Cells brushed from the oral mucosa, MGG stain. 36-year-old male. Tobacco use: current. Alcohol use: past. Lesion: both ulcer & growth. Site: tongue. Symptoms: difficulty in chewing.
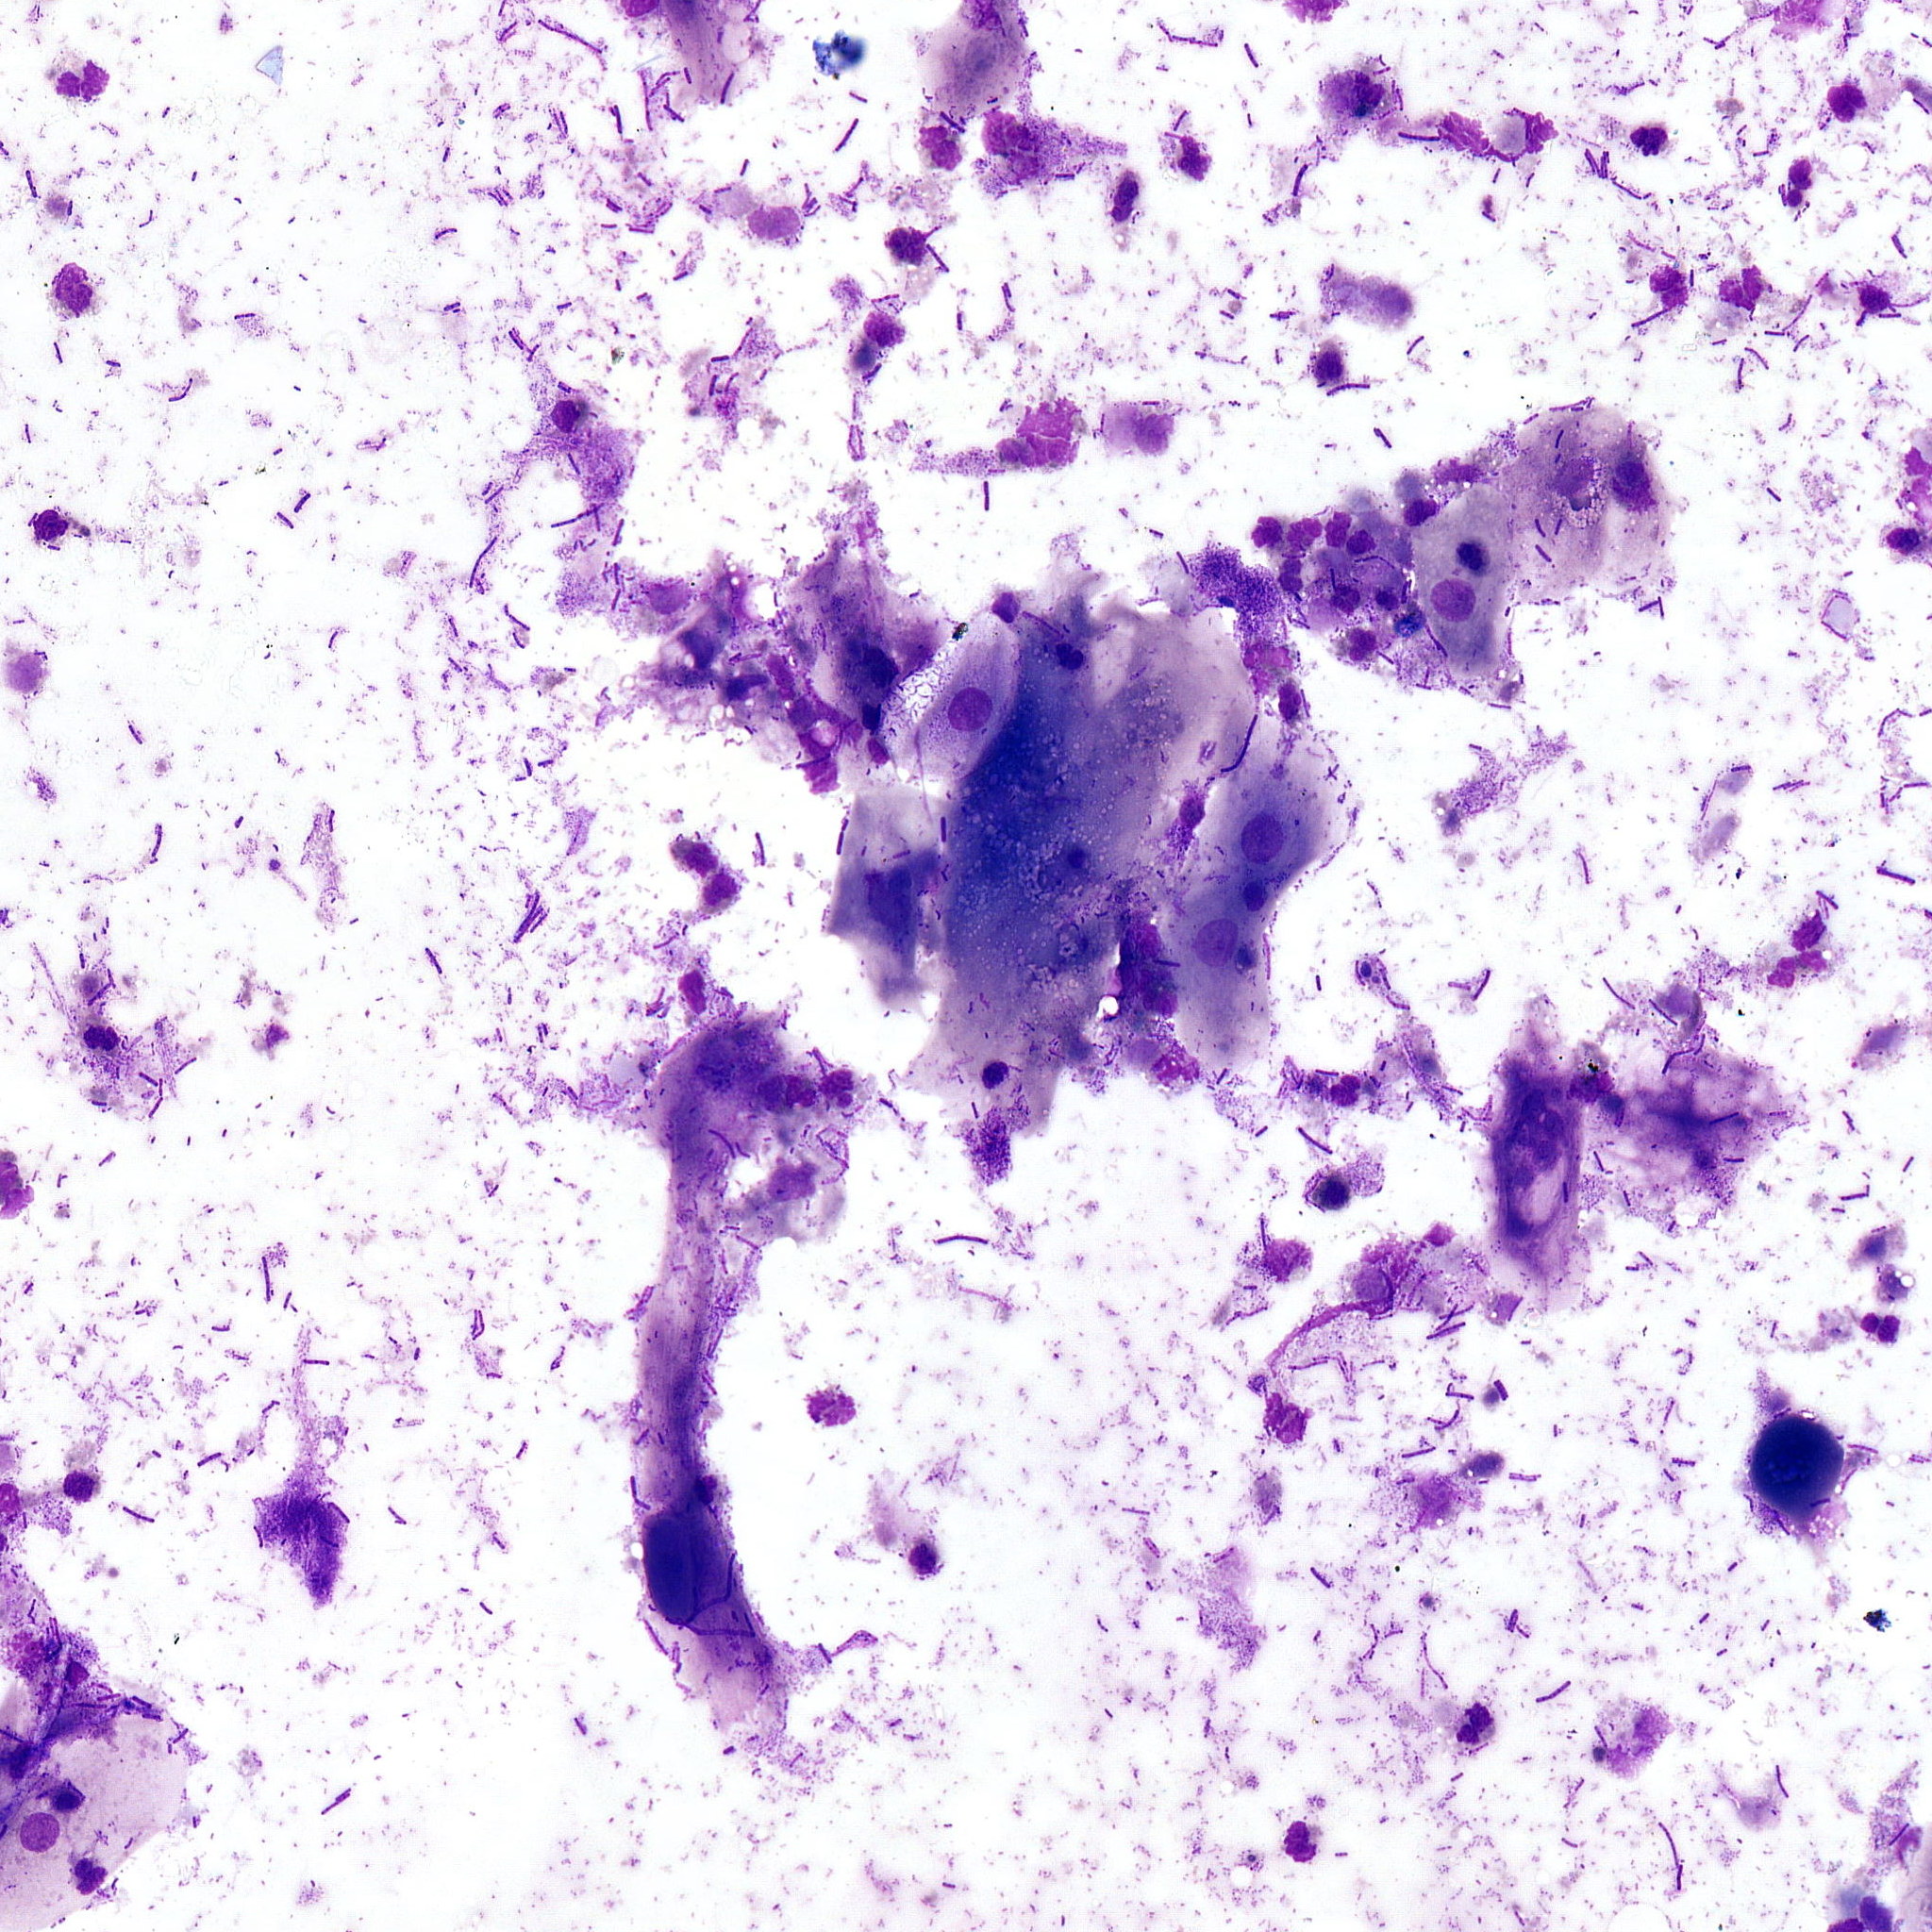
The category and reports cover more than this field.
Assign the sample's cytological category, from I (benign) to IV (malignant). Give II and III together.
Category II or III: mild changes up to atypical or suspicious cells, not definitely malignant.
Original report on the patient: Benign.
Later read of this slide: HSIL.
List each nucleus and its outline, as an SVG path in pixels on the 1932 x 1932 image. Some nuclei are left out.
Nucleus at d="M1429 597L1435 611L1441 617L1450 621H1460L1470 616L1475 603L1473 589L1464 581L1454 577L1439 582L1431 591Z"
Nucleus at d="M948 707L950 726L958 733H967L981 727L985 724L991 712L992 703L983 691L960 689L954 693Z"
Nucleus at d="M1240 841L1242 853L1249 861L1265 863L1272 859L1282 847L1285 841V833L1280 822L1274 815L1259 814L1244 824Z"
Nucleus at d="M1193 939V947L1198 956L1204 961L1219 964L1232 957L1238 944L1239 929L1237 924L1229 920L1216 919L1201 926Z"
Nucleus at d="M1522 1106L1523 1117L1527 1122H1533L1544 1110V1091L1541 1089L1531 1090L1525 1095Z"
Nucleus at d="M1543 1117L1544 1136L1548 1139H1556L1560 1136L1562 1133V1122L1559 1116L1553 1111H1548Z"
Nucleus at d="M18 1830L20 1842L25 1848L35 1852H42L55 1844L59 1836L60 1828L57 1818L51 1813L36 1812L25 1817Z"